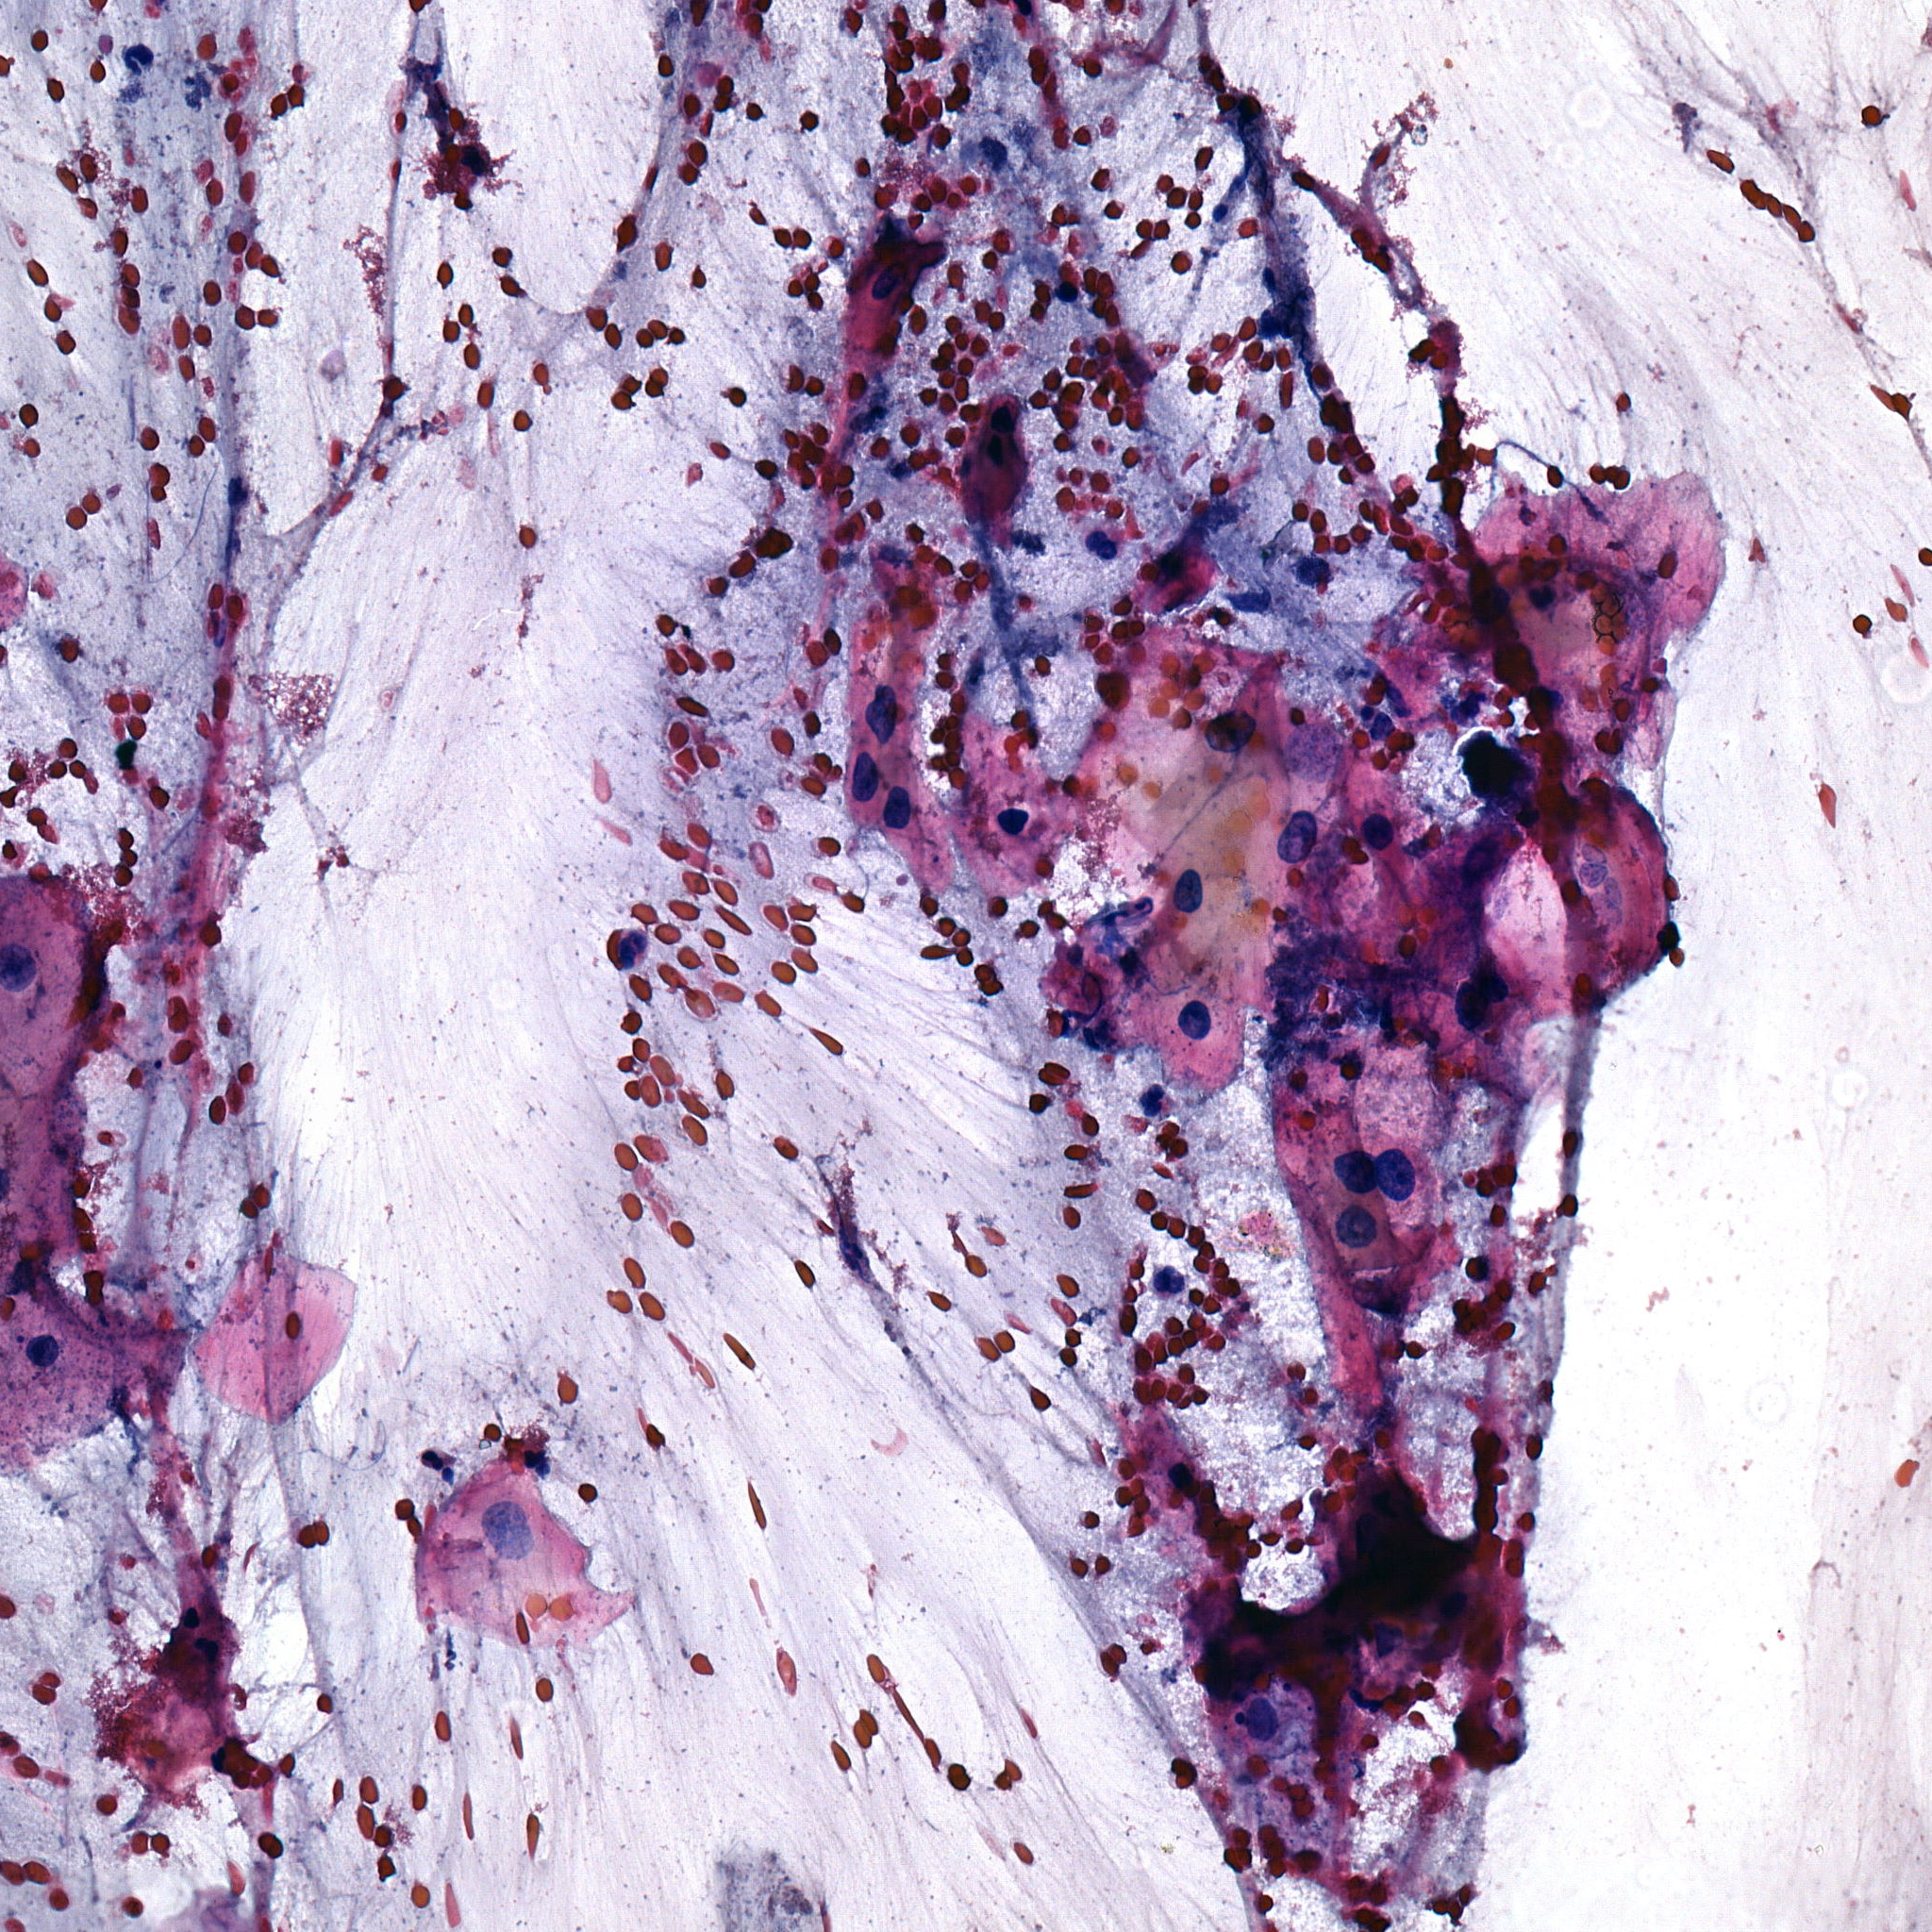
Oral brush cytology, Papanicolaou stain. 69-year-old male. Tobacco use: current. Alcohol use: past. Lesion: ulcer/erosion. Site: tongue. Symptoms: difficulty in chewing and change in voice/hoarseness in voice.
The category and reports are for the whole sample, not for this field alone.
Sample category II or III (scale I to IV): changes from mild to suspicious, short of a definite malignant diagnosis.
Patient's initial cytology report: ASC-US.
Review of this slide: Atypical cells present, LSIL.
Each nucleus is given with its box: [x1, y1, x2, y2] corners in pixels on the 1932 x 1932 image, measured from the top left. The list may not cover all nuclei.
Nuclei: [872, 266, 900, 297]; [1474, 591, 1507, 623]; [865, 685, 897, 742]; [1205, 710, 1255, 752]; [852, 752, 878, 801]; [883, 787, 910, 828]; [997, 808, 1028, 835]; [1364, 816, 1392, 849]; [1277, 810, 1316, 862]; [1582, 845, 1606, 863]; [1581, 864, 1607, 886]; [1174, 869, 1202, 912]; [0, 945, 34, 992]; [1476, 974, 1508, 1001]; [1457, 984, 1484, 1027]; [1178, 1000, 1210, 1039]; [1334, 1151, 1375, 1192]; [1374, 1149, 1414, 1200]; [1336, 1206, 1375, 1247]; [25, 1336, 58, 1366]; [480, 1500, 530, 1557]; [1248, 1703, 1277, 1740]